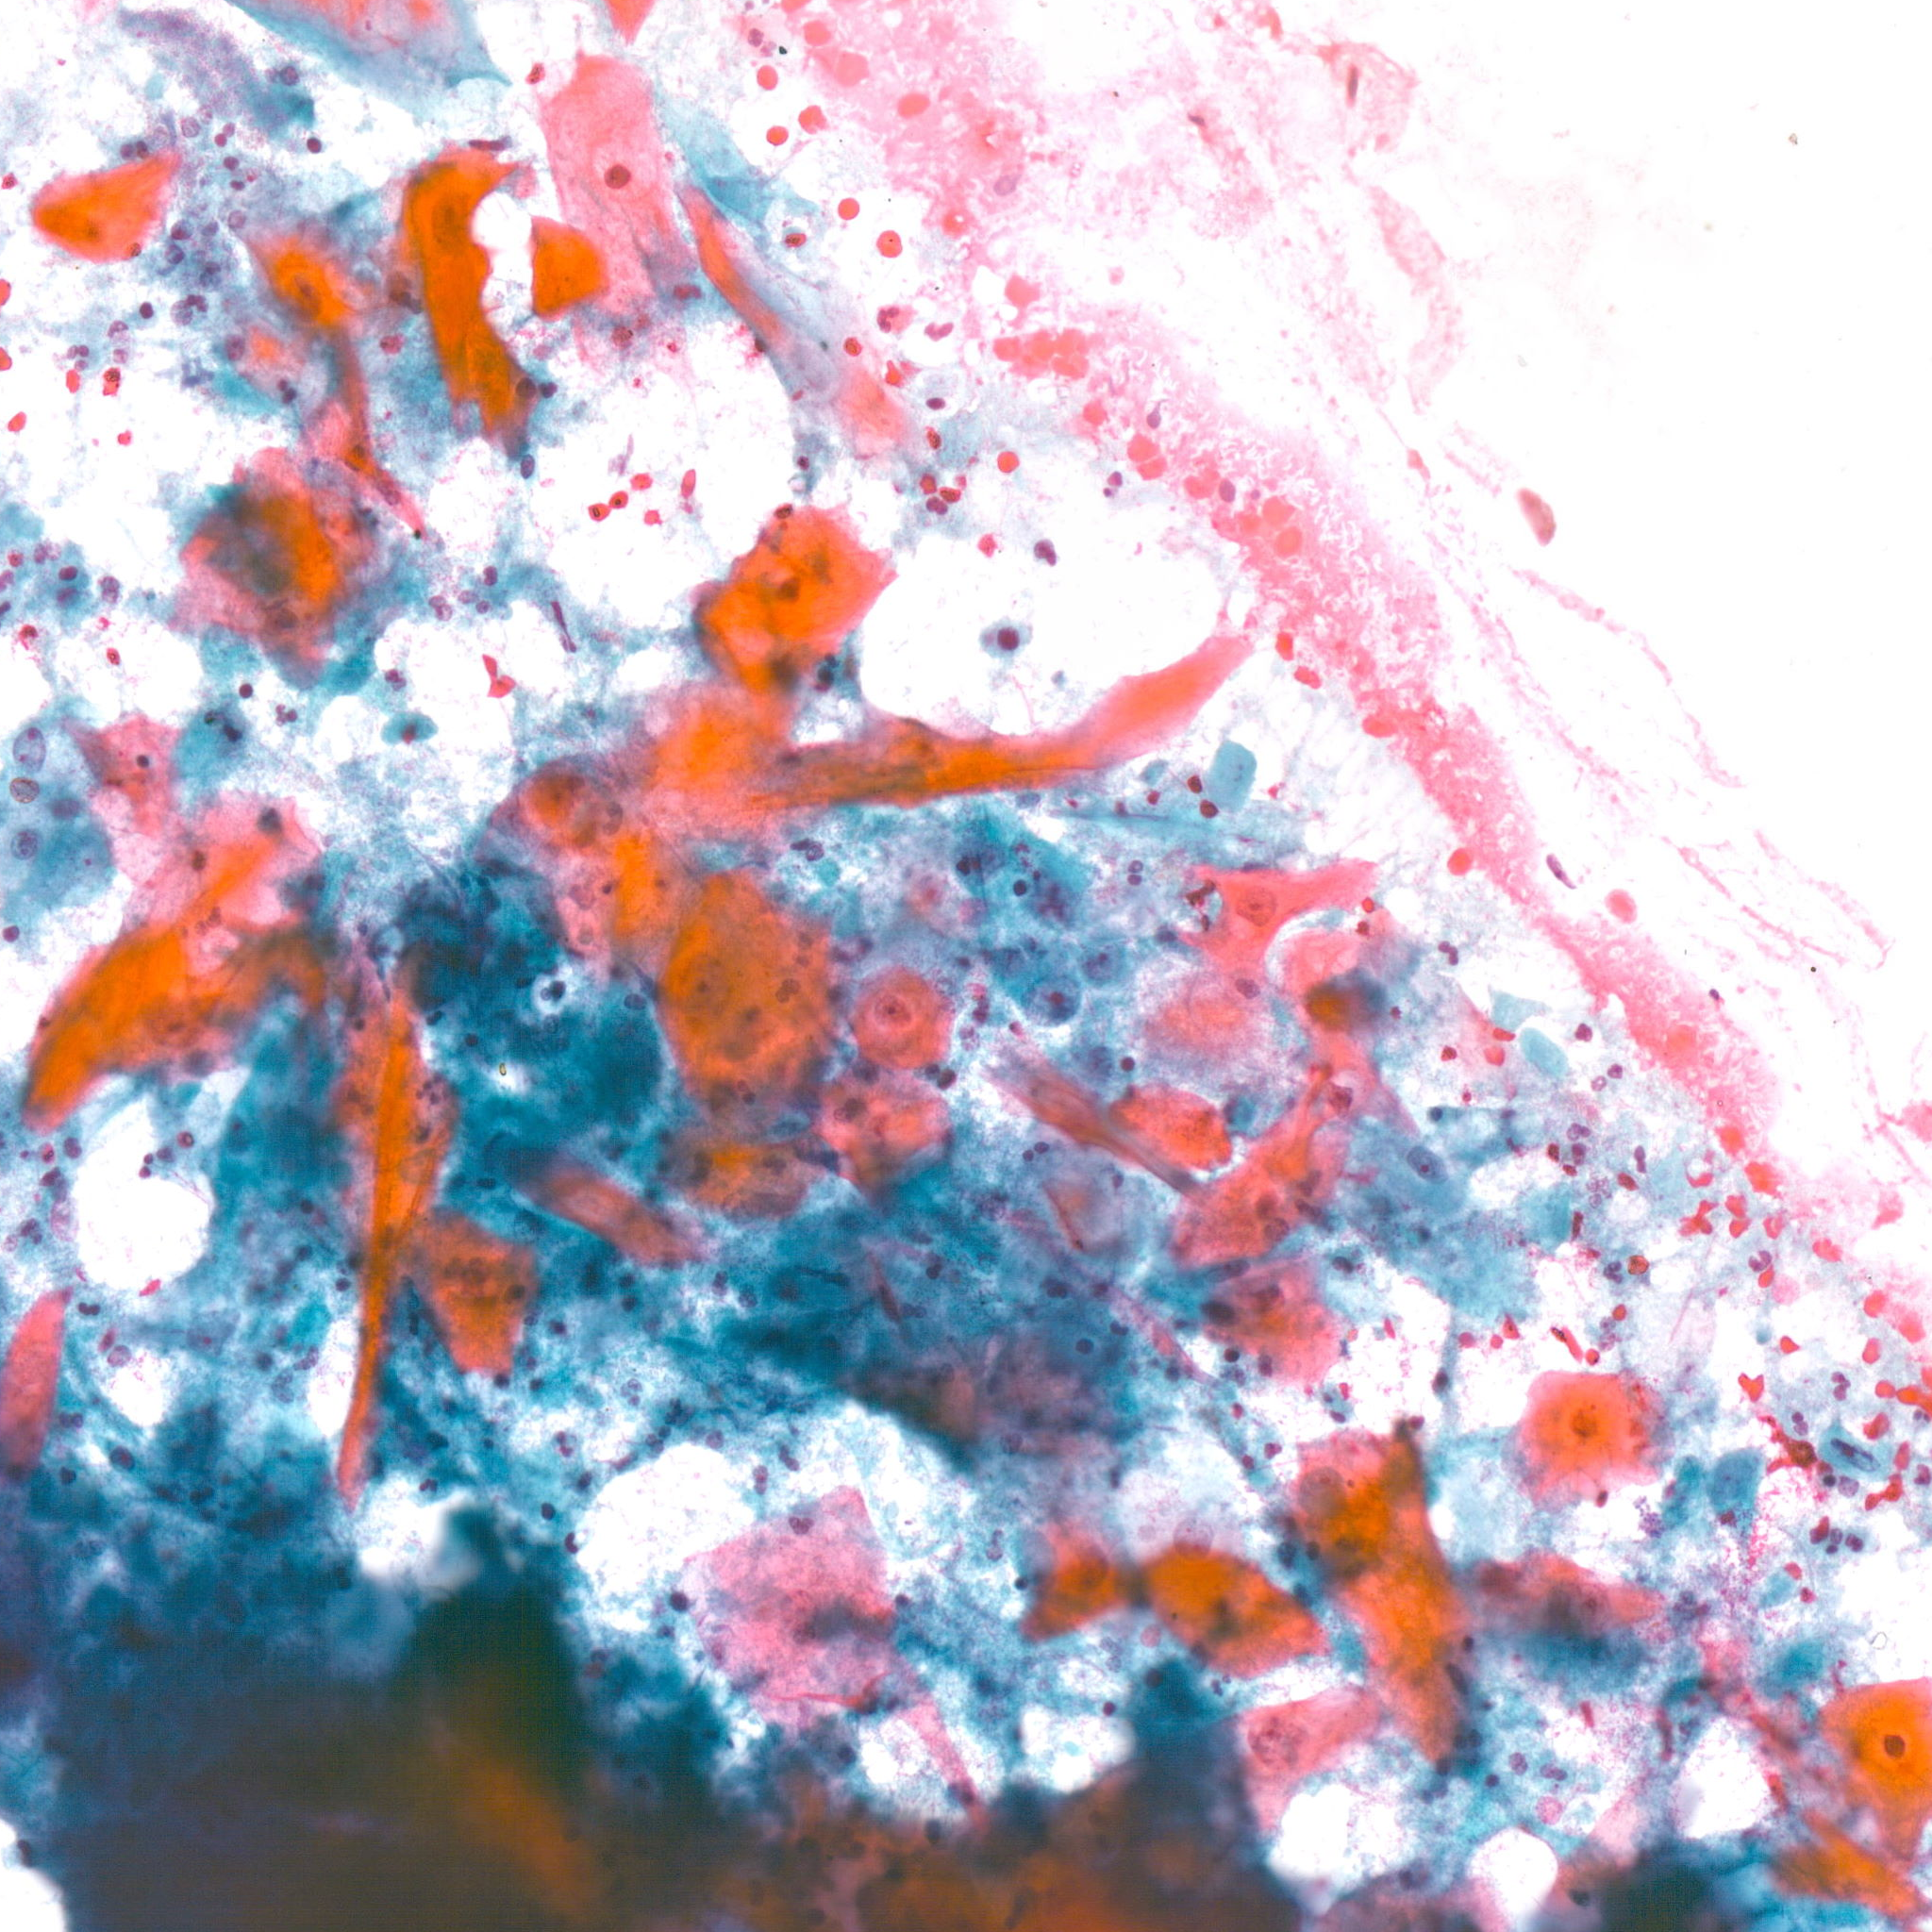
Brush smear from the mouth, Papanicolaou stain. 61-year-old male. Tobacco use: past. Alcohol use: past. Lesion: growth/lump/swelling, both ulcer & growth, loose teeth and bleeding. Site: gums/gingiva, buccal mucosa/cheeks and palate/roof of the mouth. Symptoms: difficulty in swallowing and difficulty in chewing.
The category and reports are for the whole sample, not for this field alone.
Sample category IV (scale I to IV): malignant cells with marked atypia.
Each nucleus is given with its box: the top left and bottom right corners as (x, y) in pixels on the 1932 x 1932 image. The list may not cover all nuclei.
Nuclei: (14, 726), (46, 771); (9, 776), (40, 803); (51, 797), (82, 820); (13, 828), (40, 859)
First report, for the patient: Squamous cell carcinoma.
Second report, for this slide: Malignant cells, SCC.